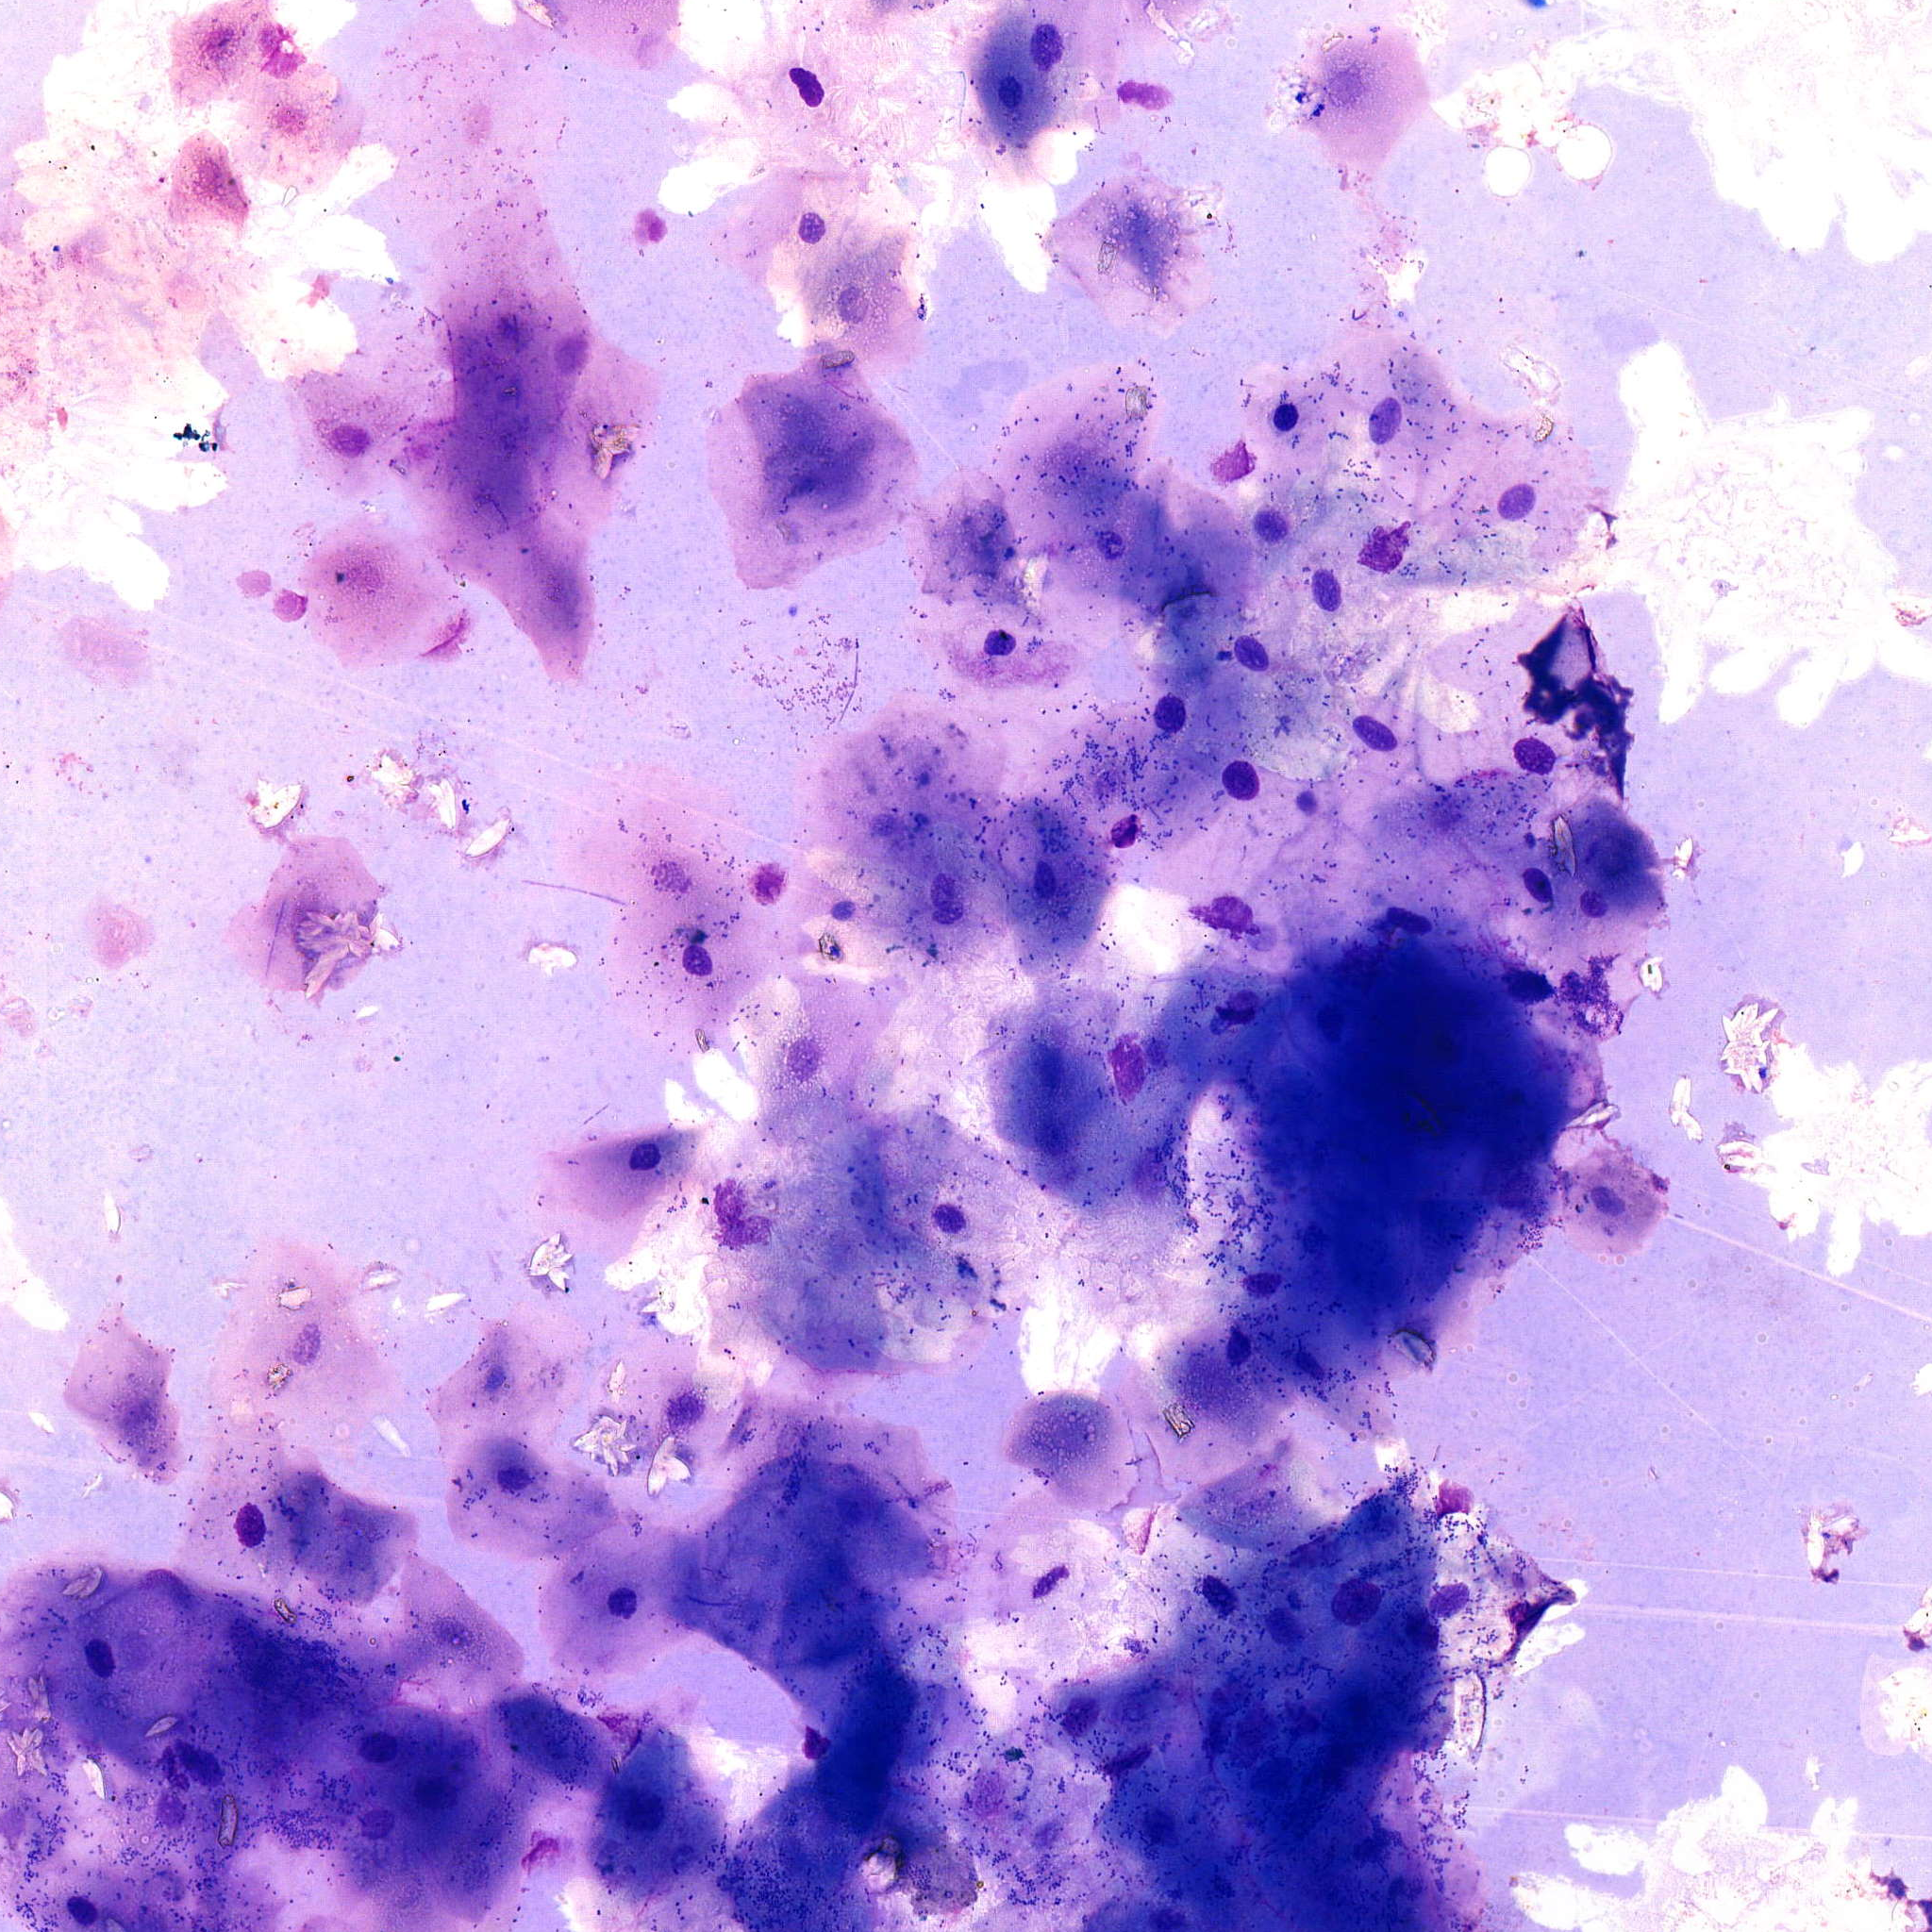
Oral exfoliative cytology (brush sample), MGG stain.
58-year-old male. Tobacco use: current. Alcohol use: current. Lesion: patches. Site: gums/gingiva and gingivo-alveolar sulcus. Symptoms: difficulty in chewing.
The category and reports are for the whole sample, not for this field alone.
Cytological category of the sample: II or III of IV, mild changes up to atypical or suspicious cells, not definitely malignant.
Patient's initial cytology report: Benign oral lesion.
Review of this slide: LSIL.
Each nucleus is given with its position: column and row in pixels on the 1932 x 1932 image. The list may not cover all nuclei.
Nuclei: column 1011, row 93; column 1285, row 416; column 1384, row 422; column 347, row 441; column 1517, row 503; column 1251, row 653; column 1169, row 714; column 1535, row 756; column 1241, row 780; column 1044, row 879; column 1538, row 888; column 1594, row 904; column 697, row 959; column 1528, row 985; column 803, row 1058; column 645, row 1156; column 949, row 1218; column 1264, row 1284; column 1239, row 1347; column 516, row 1477; column 250, row 1525; column 1220, row 1596; column 1357, row 1601; column 622, row 1603; column 1286, row 1627; column 1425, row 1633; column 99, row 1657; column 1079, row 1718; column 378, row 1747; column 200, row 1764; column 1274, row 1777; column 437, row 1793; column 644, row 1812; column 82, row 1910